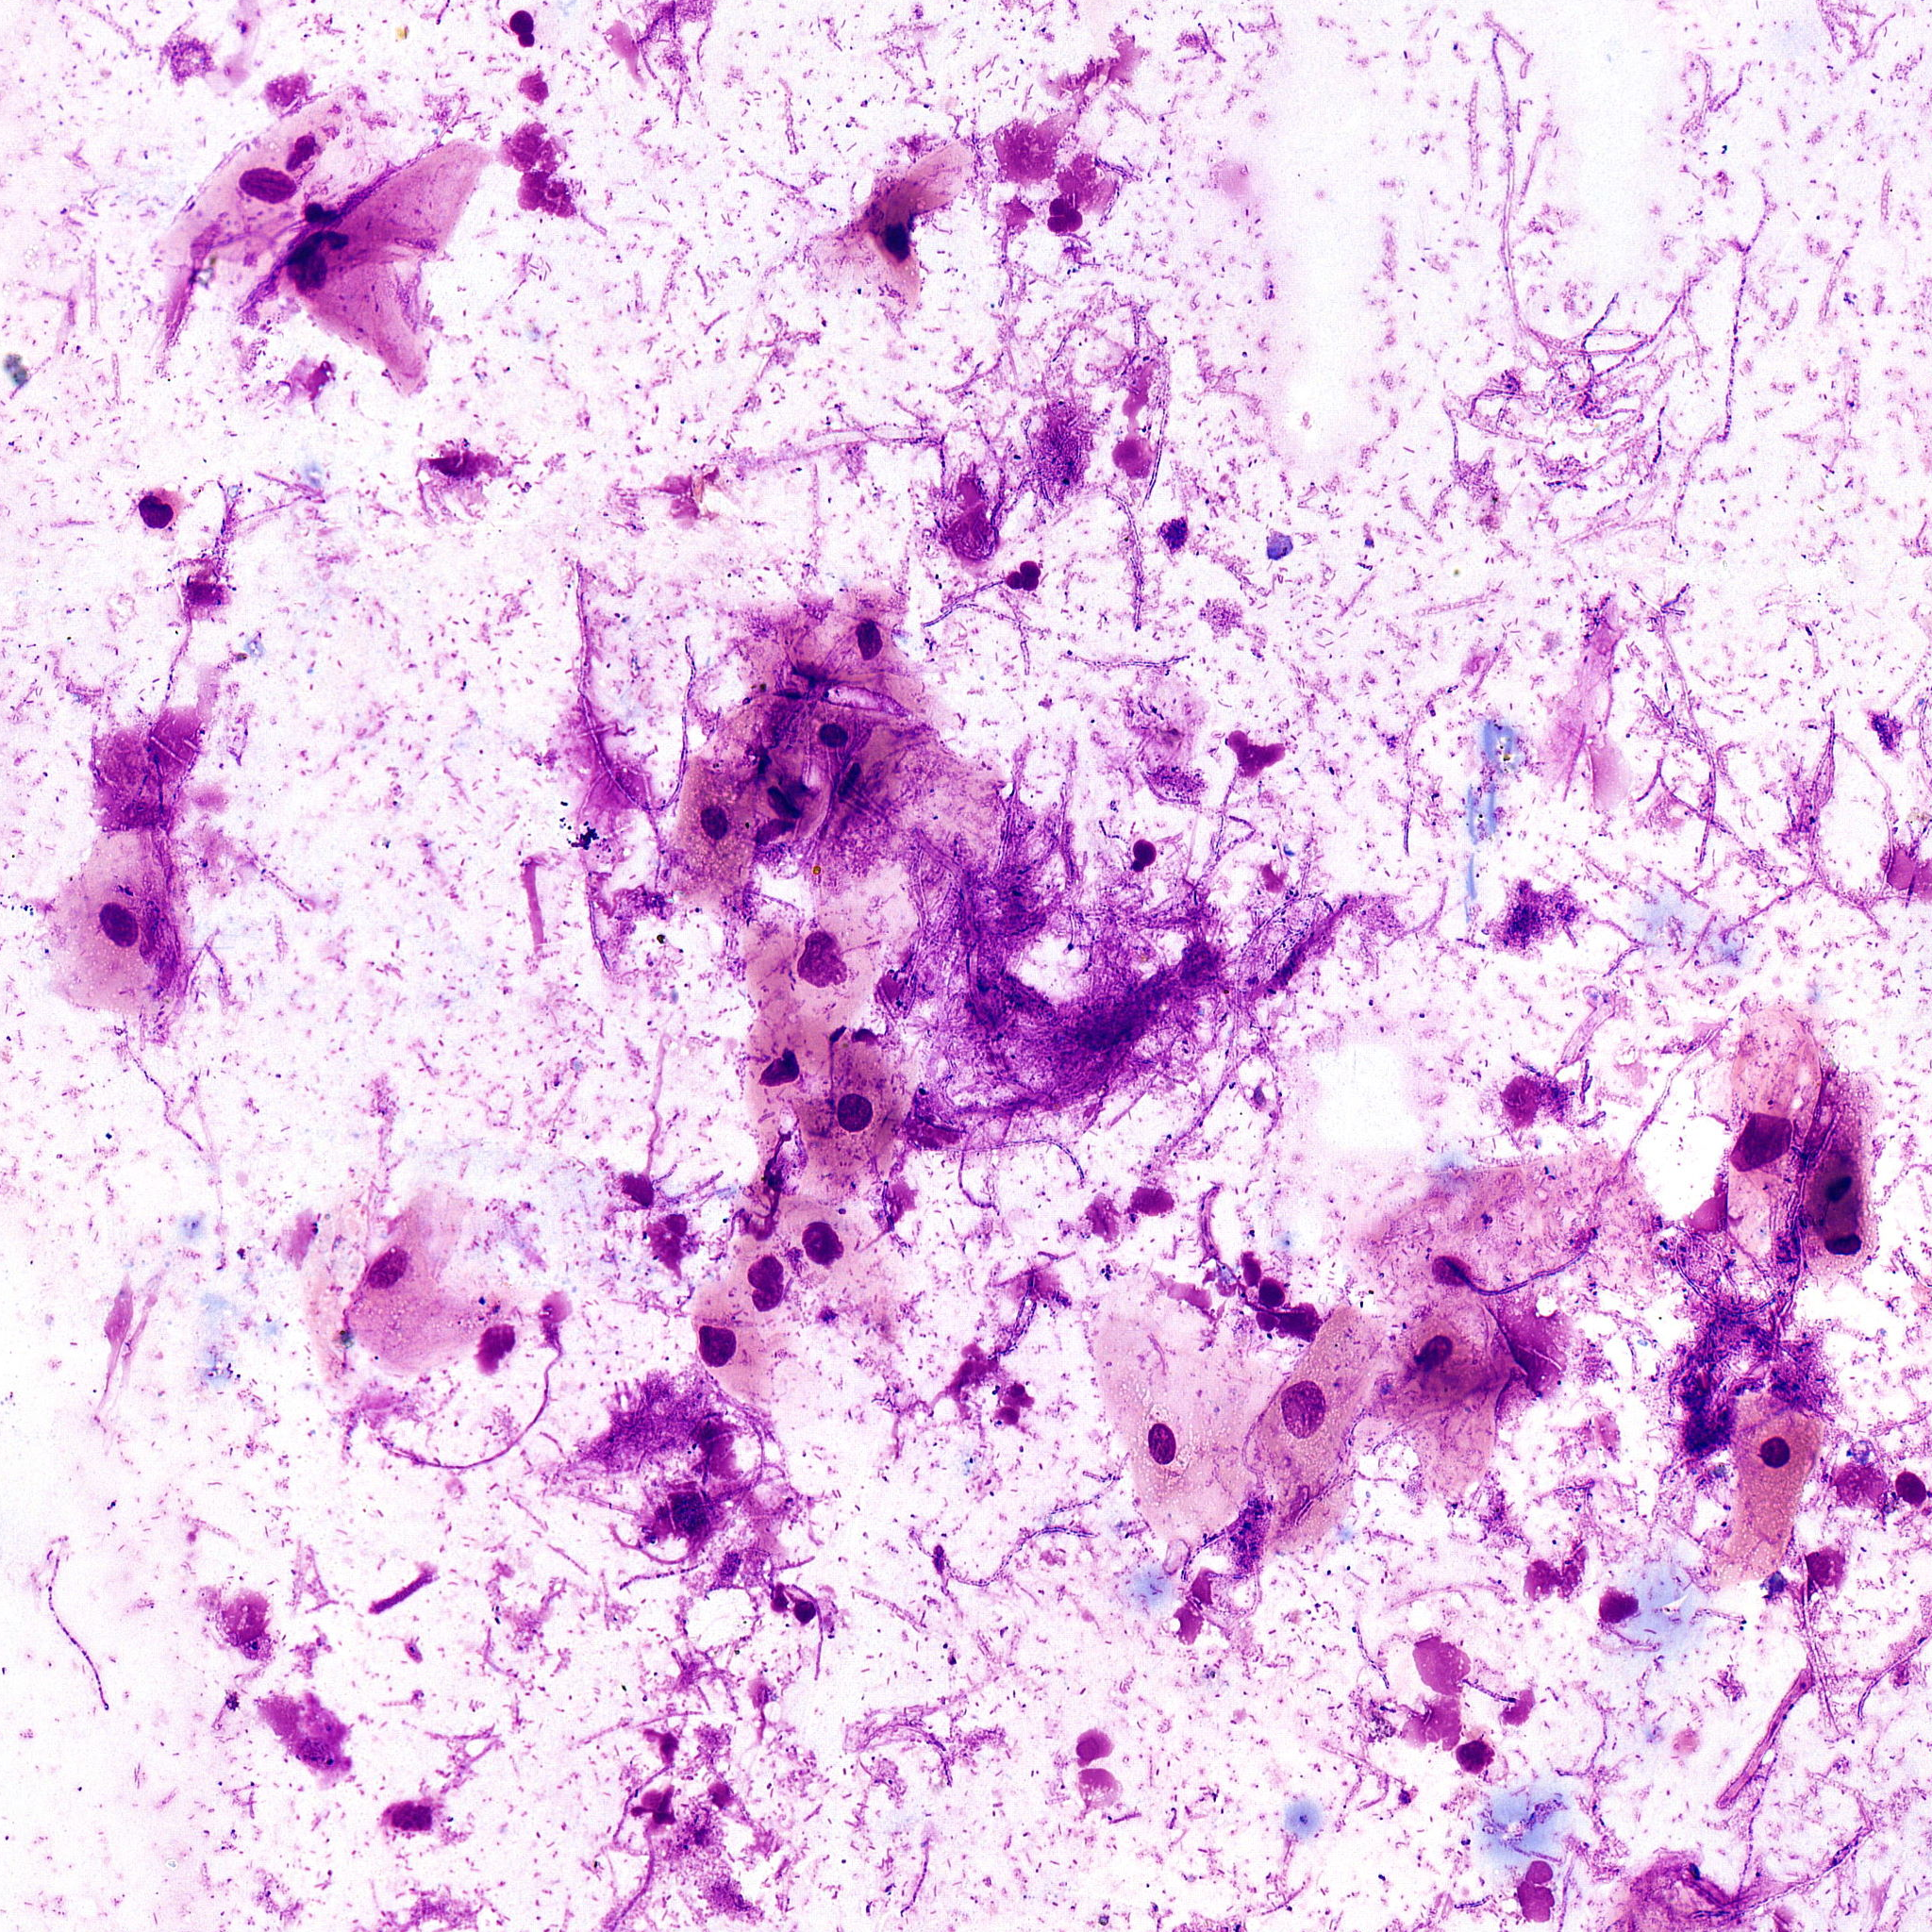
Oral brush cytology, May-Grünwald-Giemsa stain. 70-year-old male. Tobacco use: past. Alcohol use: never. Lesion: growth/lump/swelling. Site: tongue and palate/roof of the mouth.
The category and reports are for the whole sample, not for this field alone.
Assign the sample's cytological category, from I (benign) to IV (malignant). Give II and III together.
Category IV: malignant cells.
Original report on the patient: Squamous cell carcinoma.
Later read of this slide: Enlarged nucleus, nuclear pleomorphism, N/C ratio, crumpled chromatin; SCC.
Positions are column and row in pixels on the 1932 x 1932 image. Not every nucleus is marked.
Nuclei: column 267, row 185; column 898, row 242; column 308, row 272; column 869, row 640; column 834, row 736; column 714, row 822; column 119, row 924; column 822, row 958; column 778, row 1074; column 855, row 1112; column 1839, row 1189; column 822, row 1243; column 386, row 1267; column 1452, row 1271; column 765, row 1283; column 717, row 1346; column 1432, row 1353; column 1303, row 1409; column 1161, row 1443; column 1774, row 1451